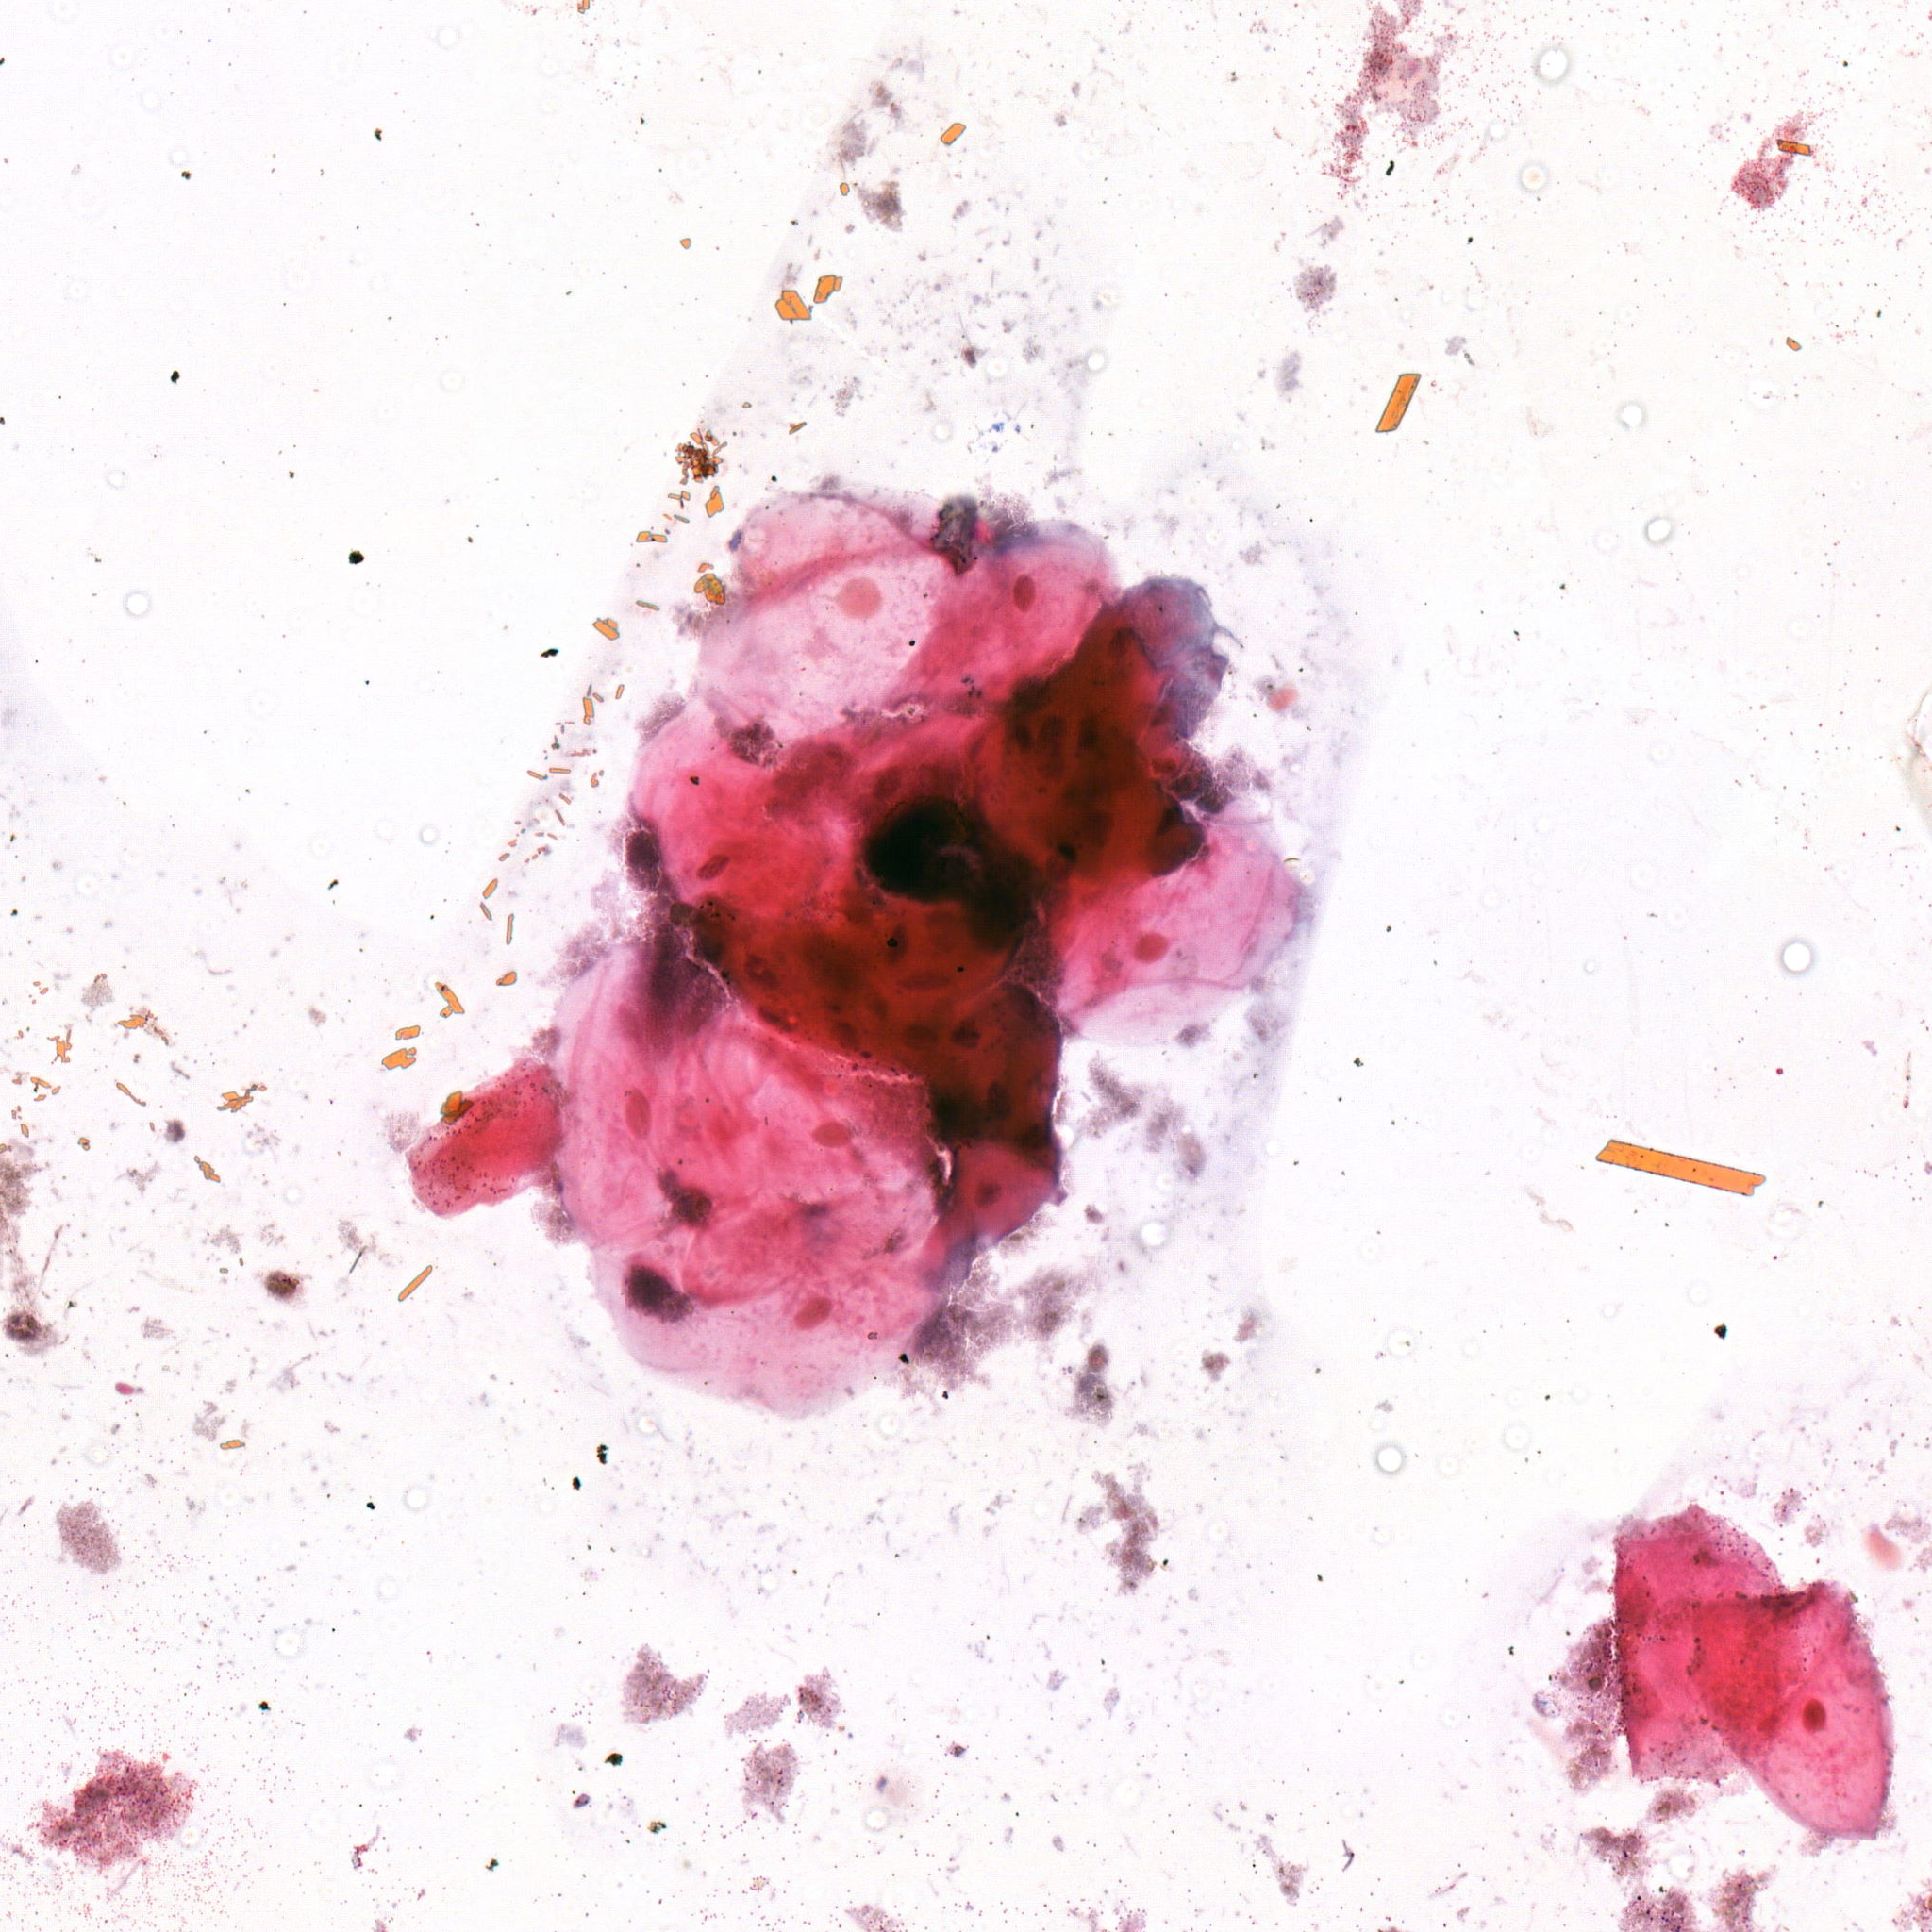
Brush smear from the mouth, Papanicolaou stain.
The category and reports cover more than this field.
Cytological category of the sample: I of IV, benign squamous cells without atypia.
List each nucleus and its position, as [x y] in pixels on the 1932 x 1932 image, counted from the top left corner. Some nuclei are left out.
Nuclei: [1025 593]; [860 597]; [1121 642]; [1089 733]; [888 782]; [714 867]; [1154 948]; [921 1039]; [999 1100]; [639 1113]; [832 1134]; [988 1196]; [813 1314]; [1814 1716]
Original report on the patient: Normal.
Later read of this slide: Normal.